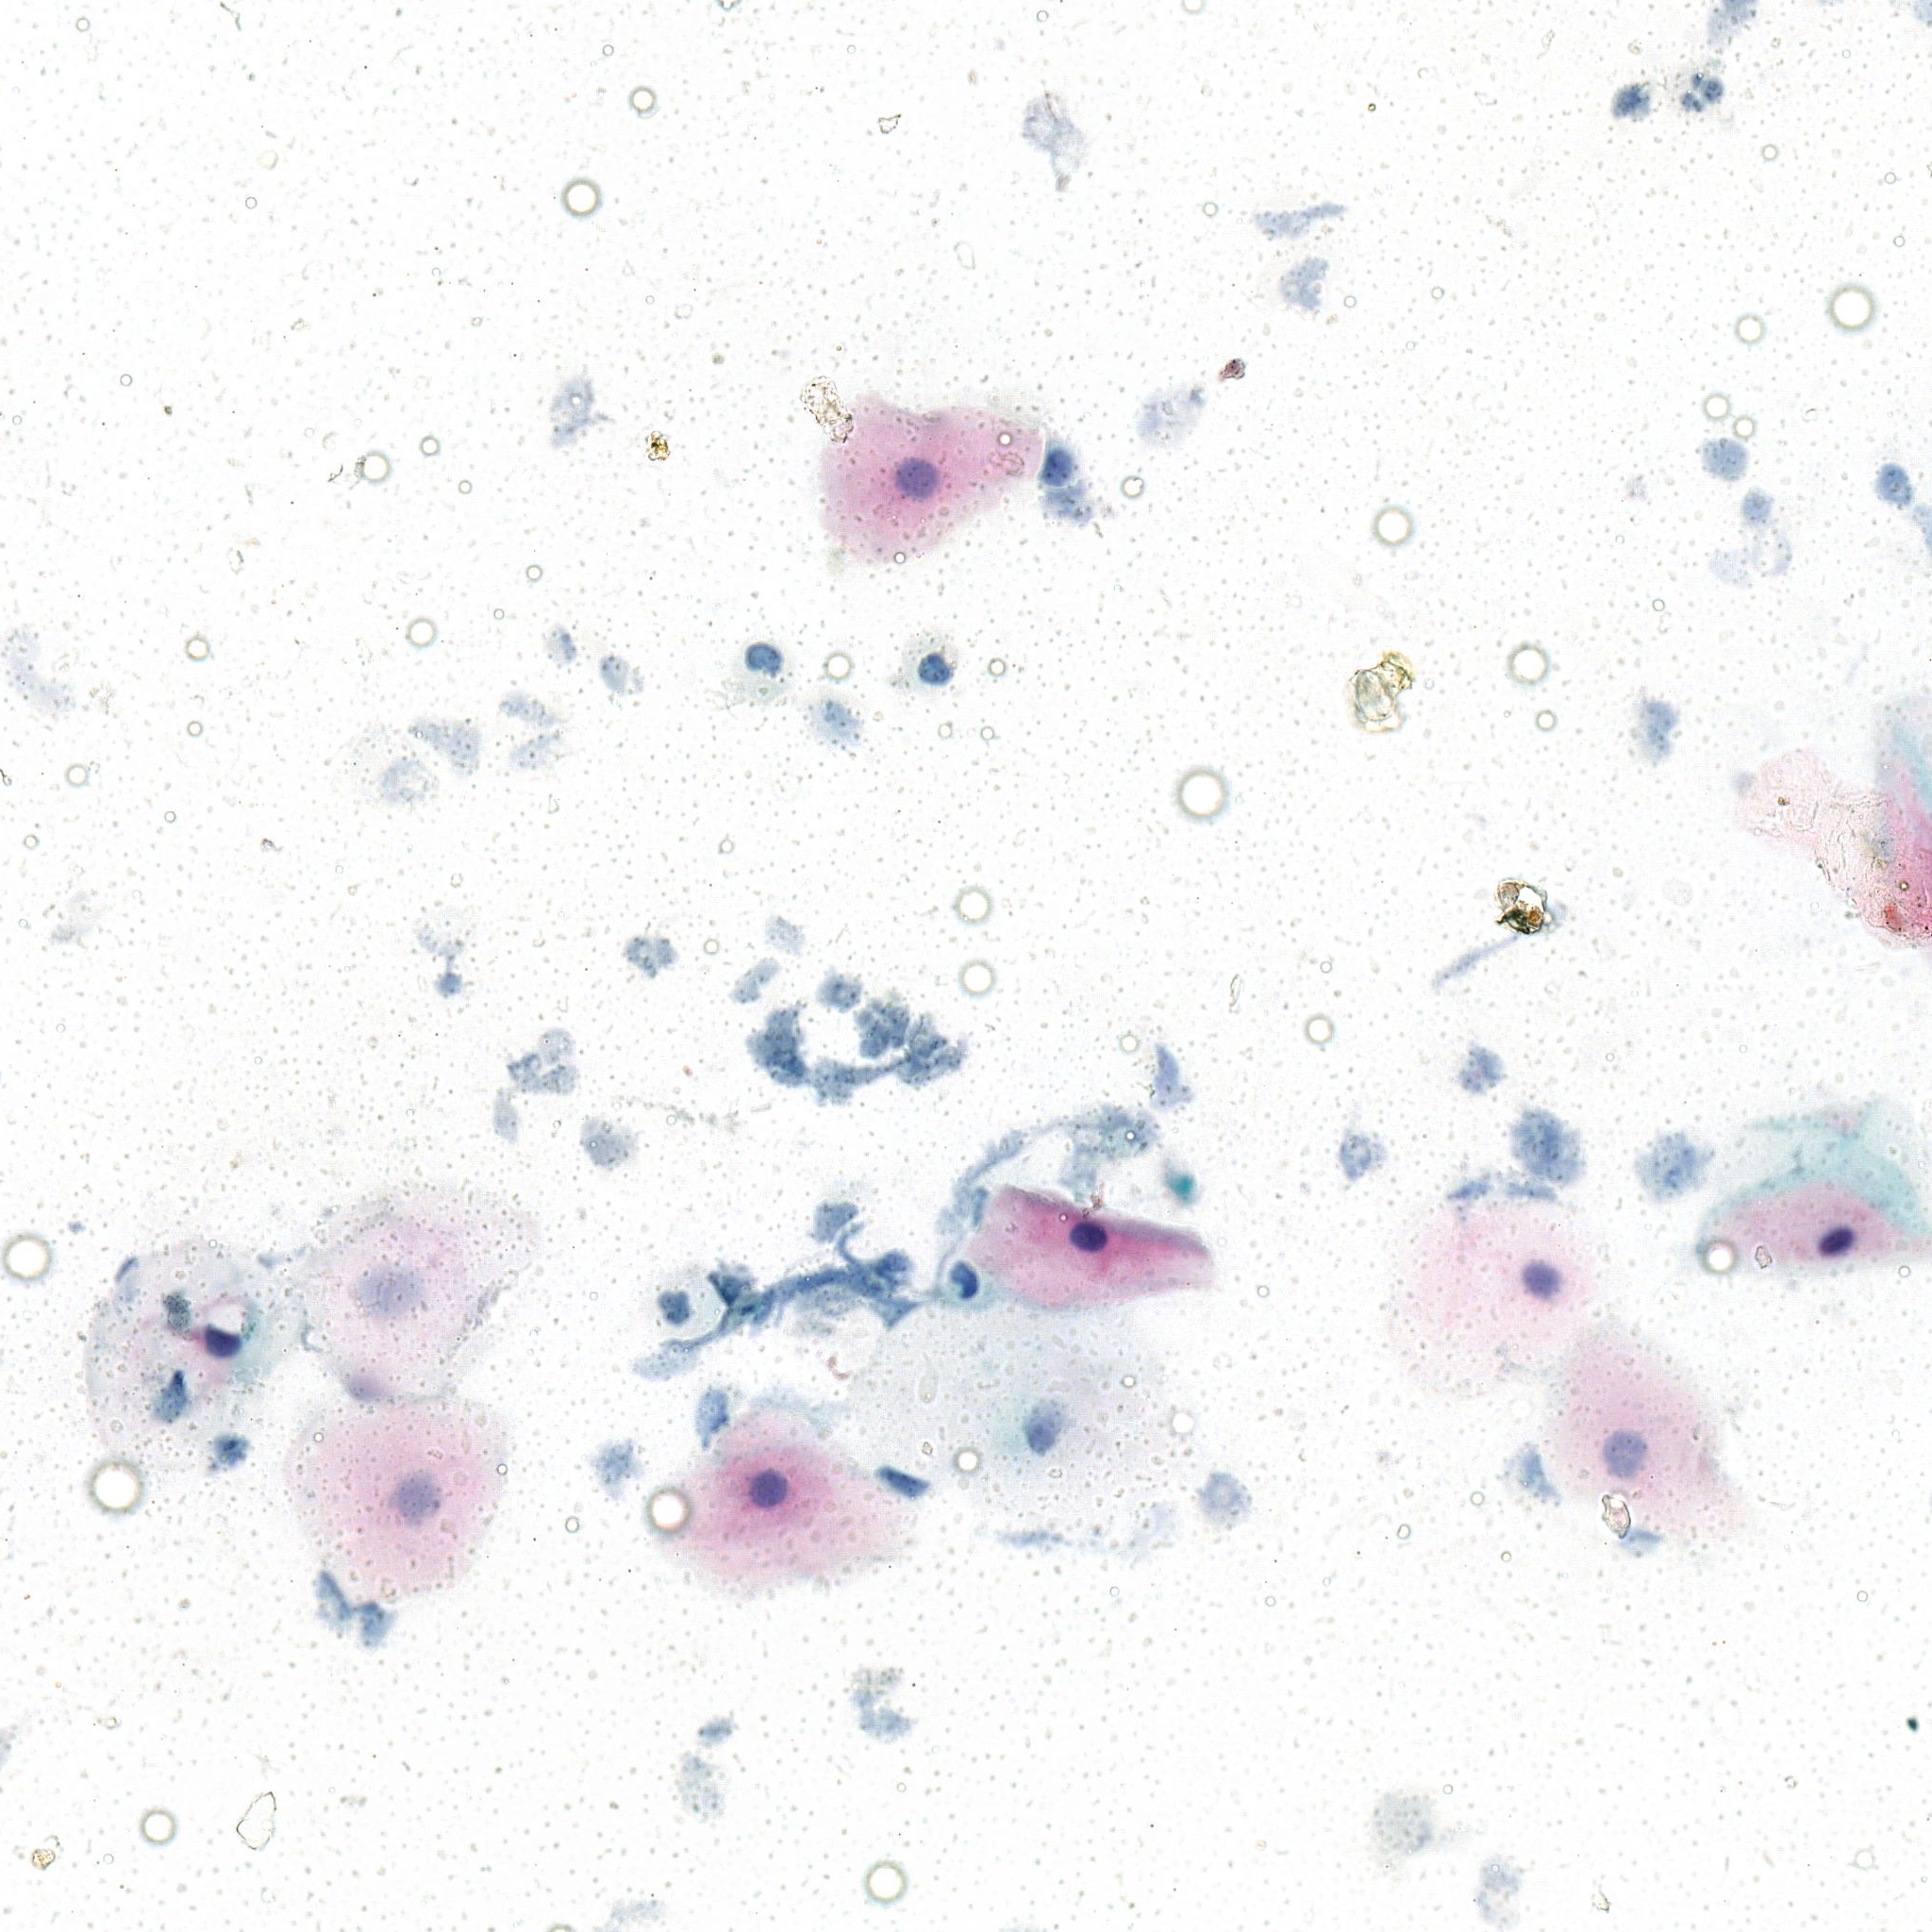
Oral exfoliative cytology (brush sample), Pap stain.
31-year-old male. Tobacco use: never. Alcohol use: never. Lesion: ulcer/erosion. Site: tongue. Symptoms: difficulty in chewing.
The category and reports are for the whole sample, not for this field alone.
Sample category II or III (scale I to IV): changes from mild to suspicious, short of a definite malignant diagnosis.
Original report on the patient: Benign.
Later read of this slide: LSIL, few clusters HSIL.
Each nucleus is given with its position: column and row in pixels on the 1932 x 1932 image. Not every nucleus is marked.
Nuclei: column 917, row 478; column 1089, row 1235; column 1836, row 1241; column 1541, row 1280; column 1624, row 1453; column 768, row 1488; column 415, row 1497